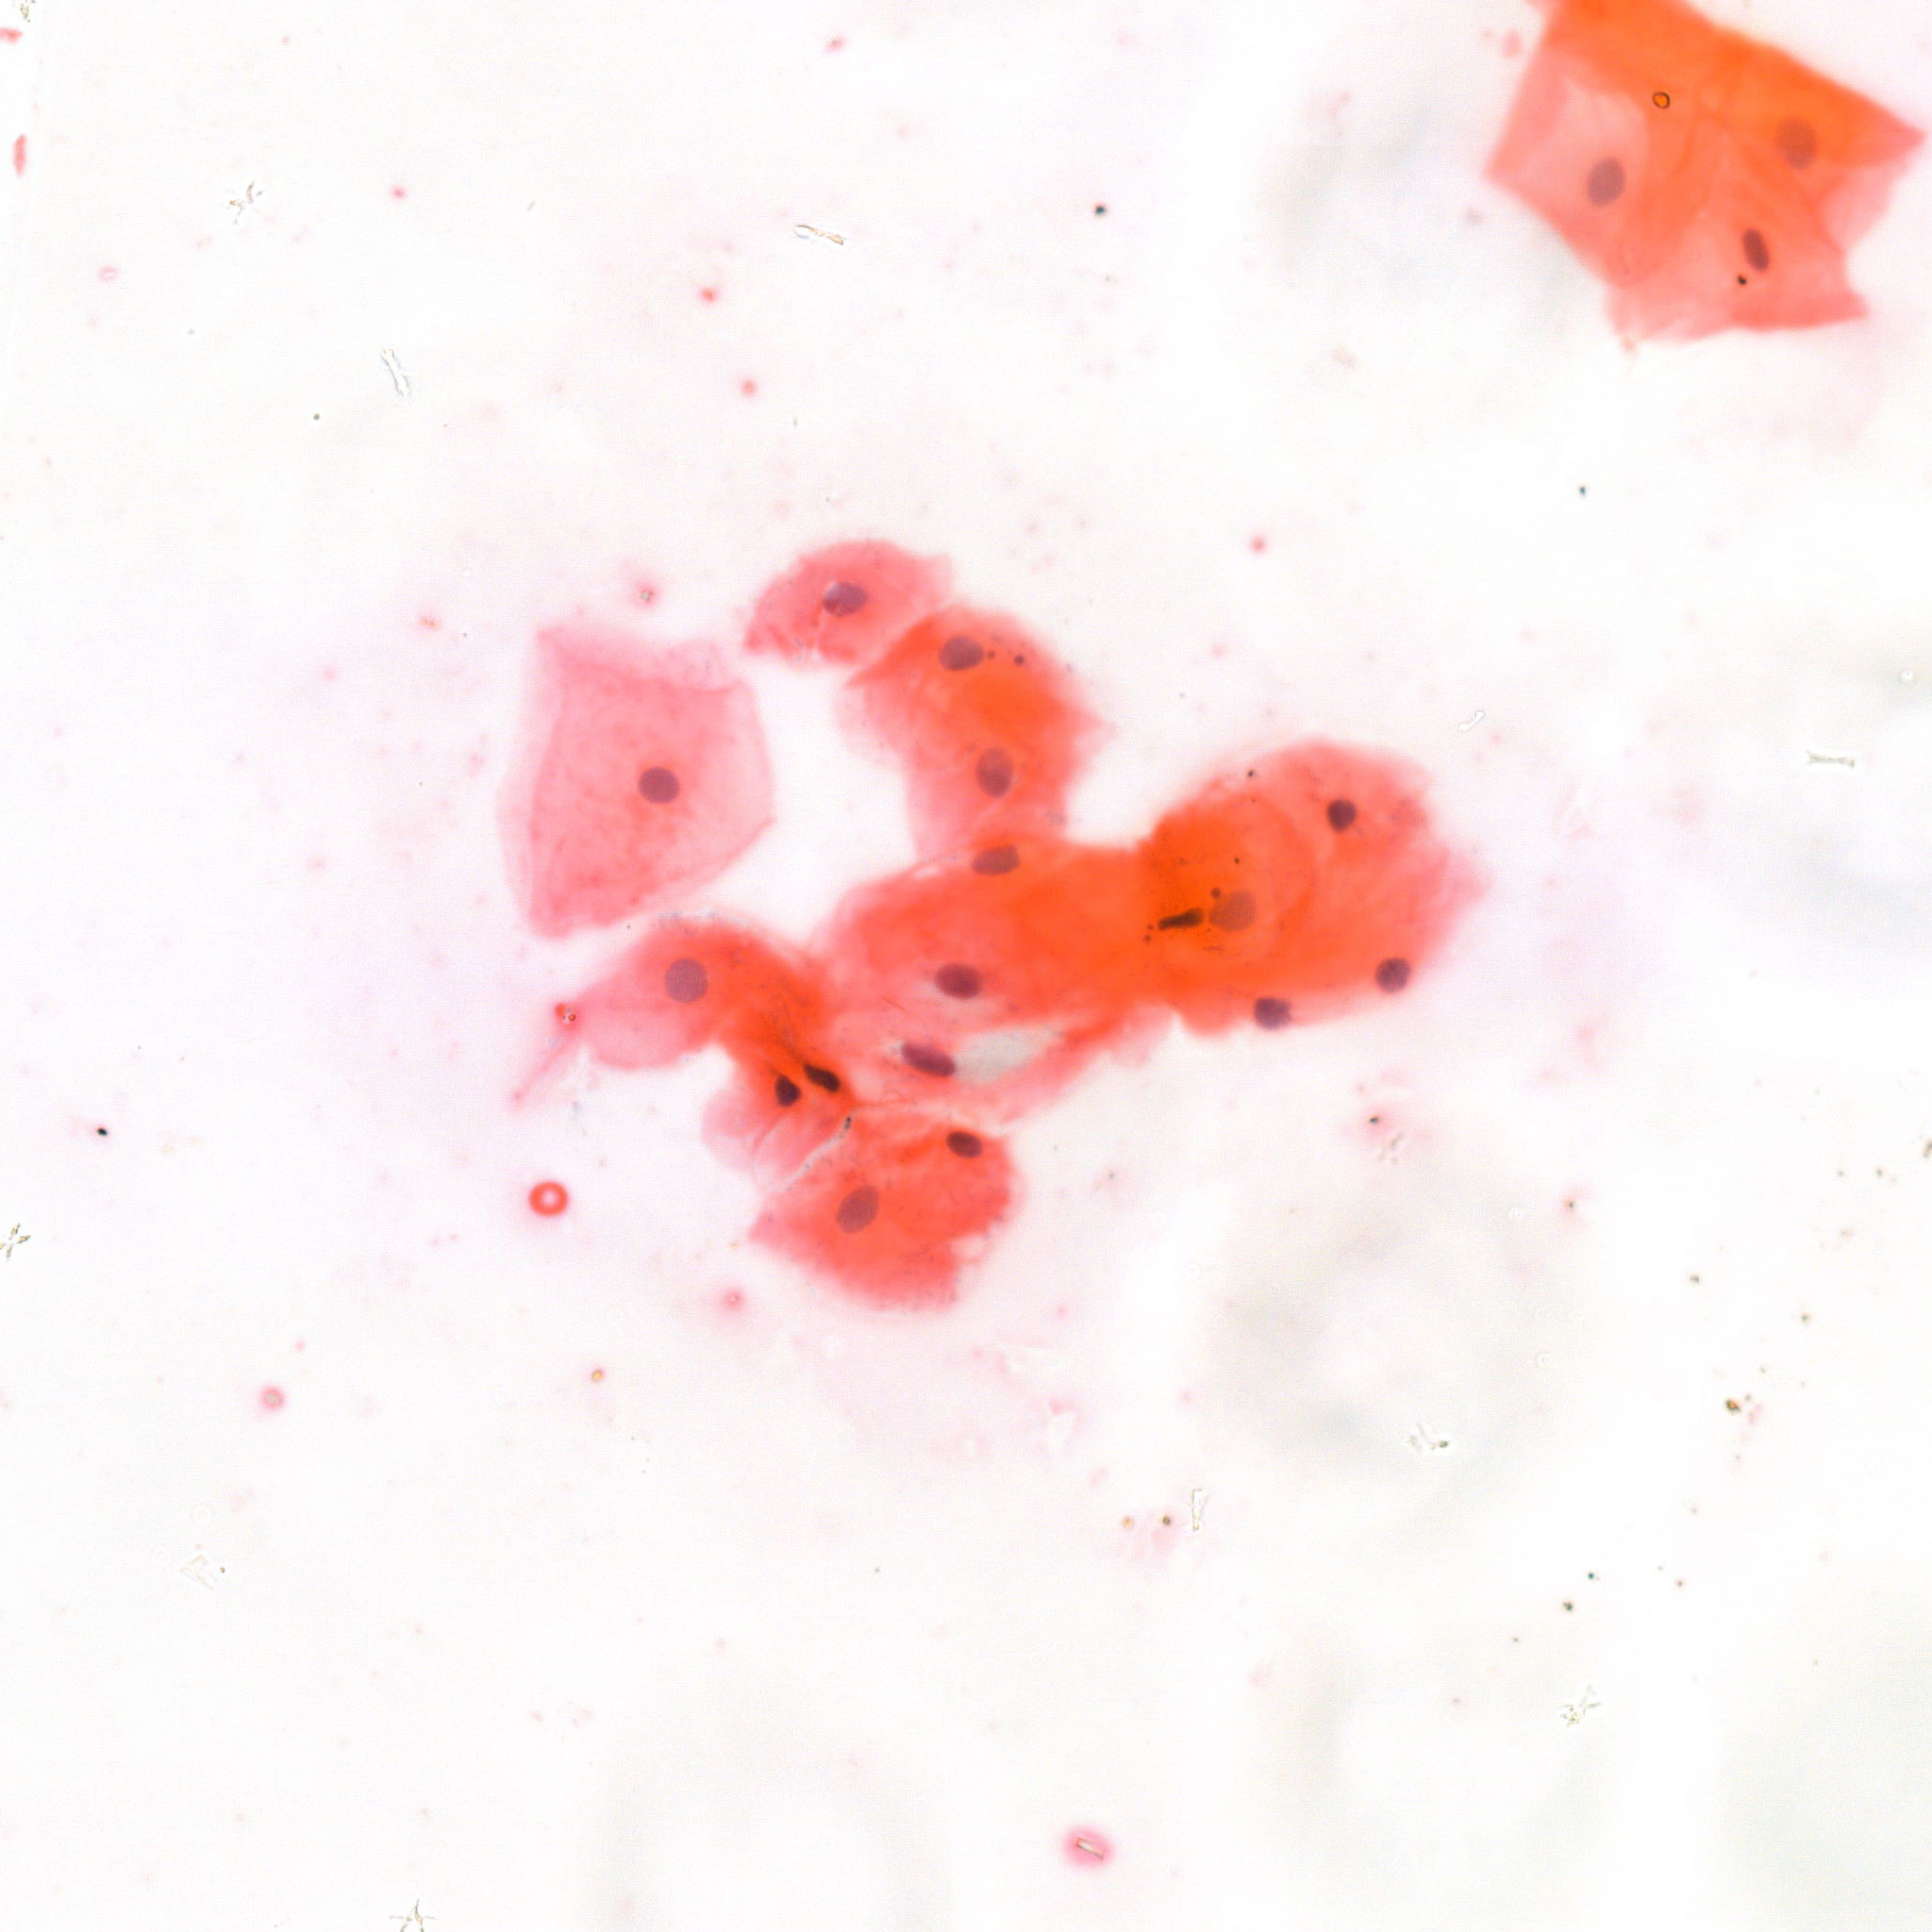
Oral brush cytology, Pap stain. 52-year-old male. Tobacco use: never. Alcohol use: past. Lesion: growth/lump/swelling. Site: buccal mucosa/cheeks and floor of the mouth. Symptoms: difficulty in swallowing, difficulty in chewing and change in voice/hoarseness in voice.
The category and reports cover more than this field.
The sample was graded category I on a scale from I to IV: normal or benign squamous epithelial cells, no cytological atypia.
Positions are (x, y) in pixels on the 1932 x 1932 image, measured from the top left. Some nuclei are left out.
Nuclei: (1797, 143); (1606, 183); (1757, 250); (845, 599); (960, 653); (995, 773); (659, 786); (1341, 816); (996, 860); (1233, 912); (1393, 974); (958, 979); (685, 982); (1273, 1014); (928, 1059); (788, 1091); (965, 1145); (858, 1210)
Patient's initial cytology report: Normal.
Review of this slide: Normal.